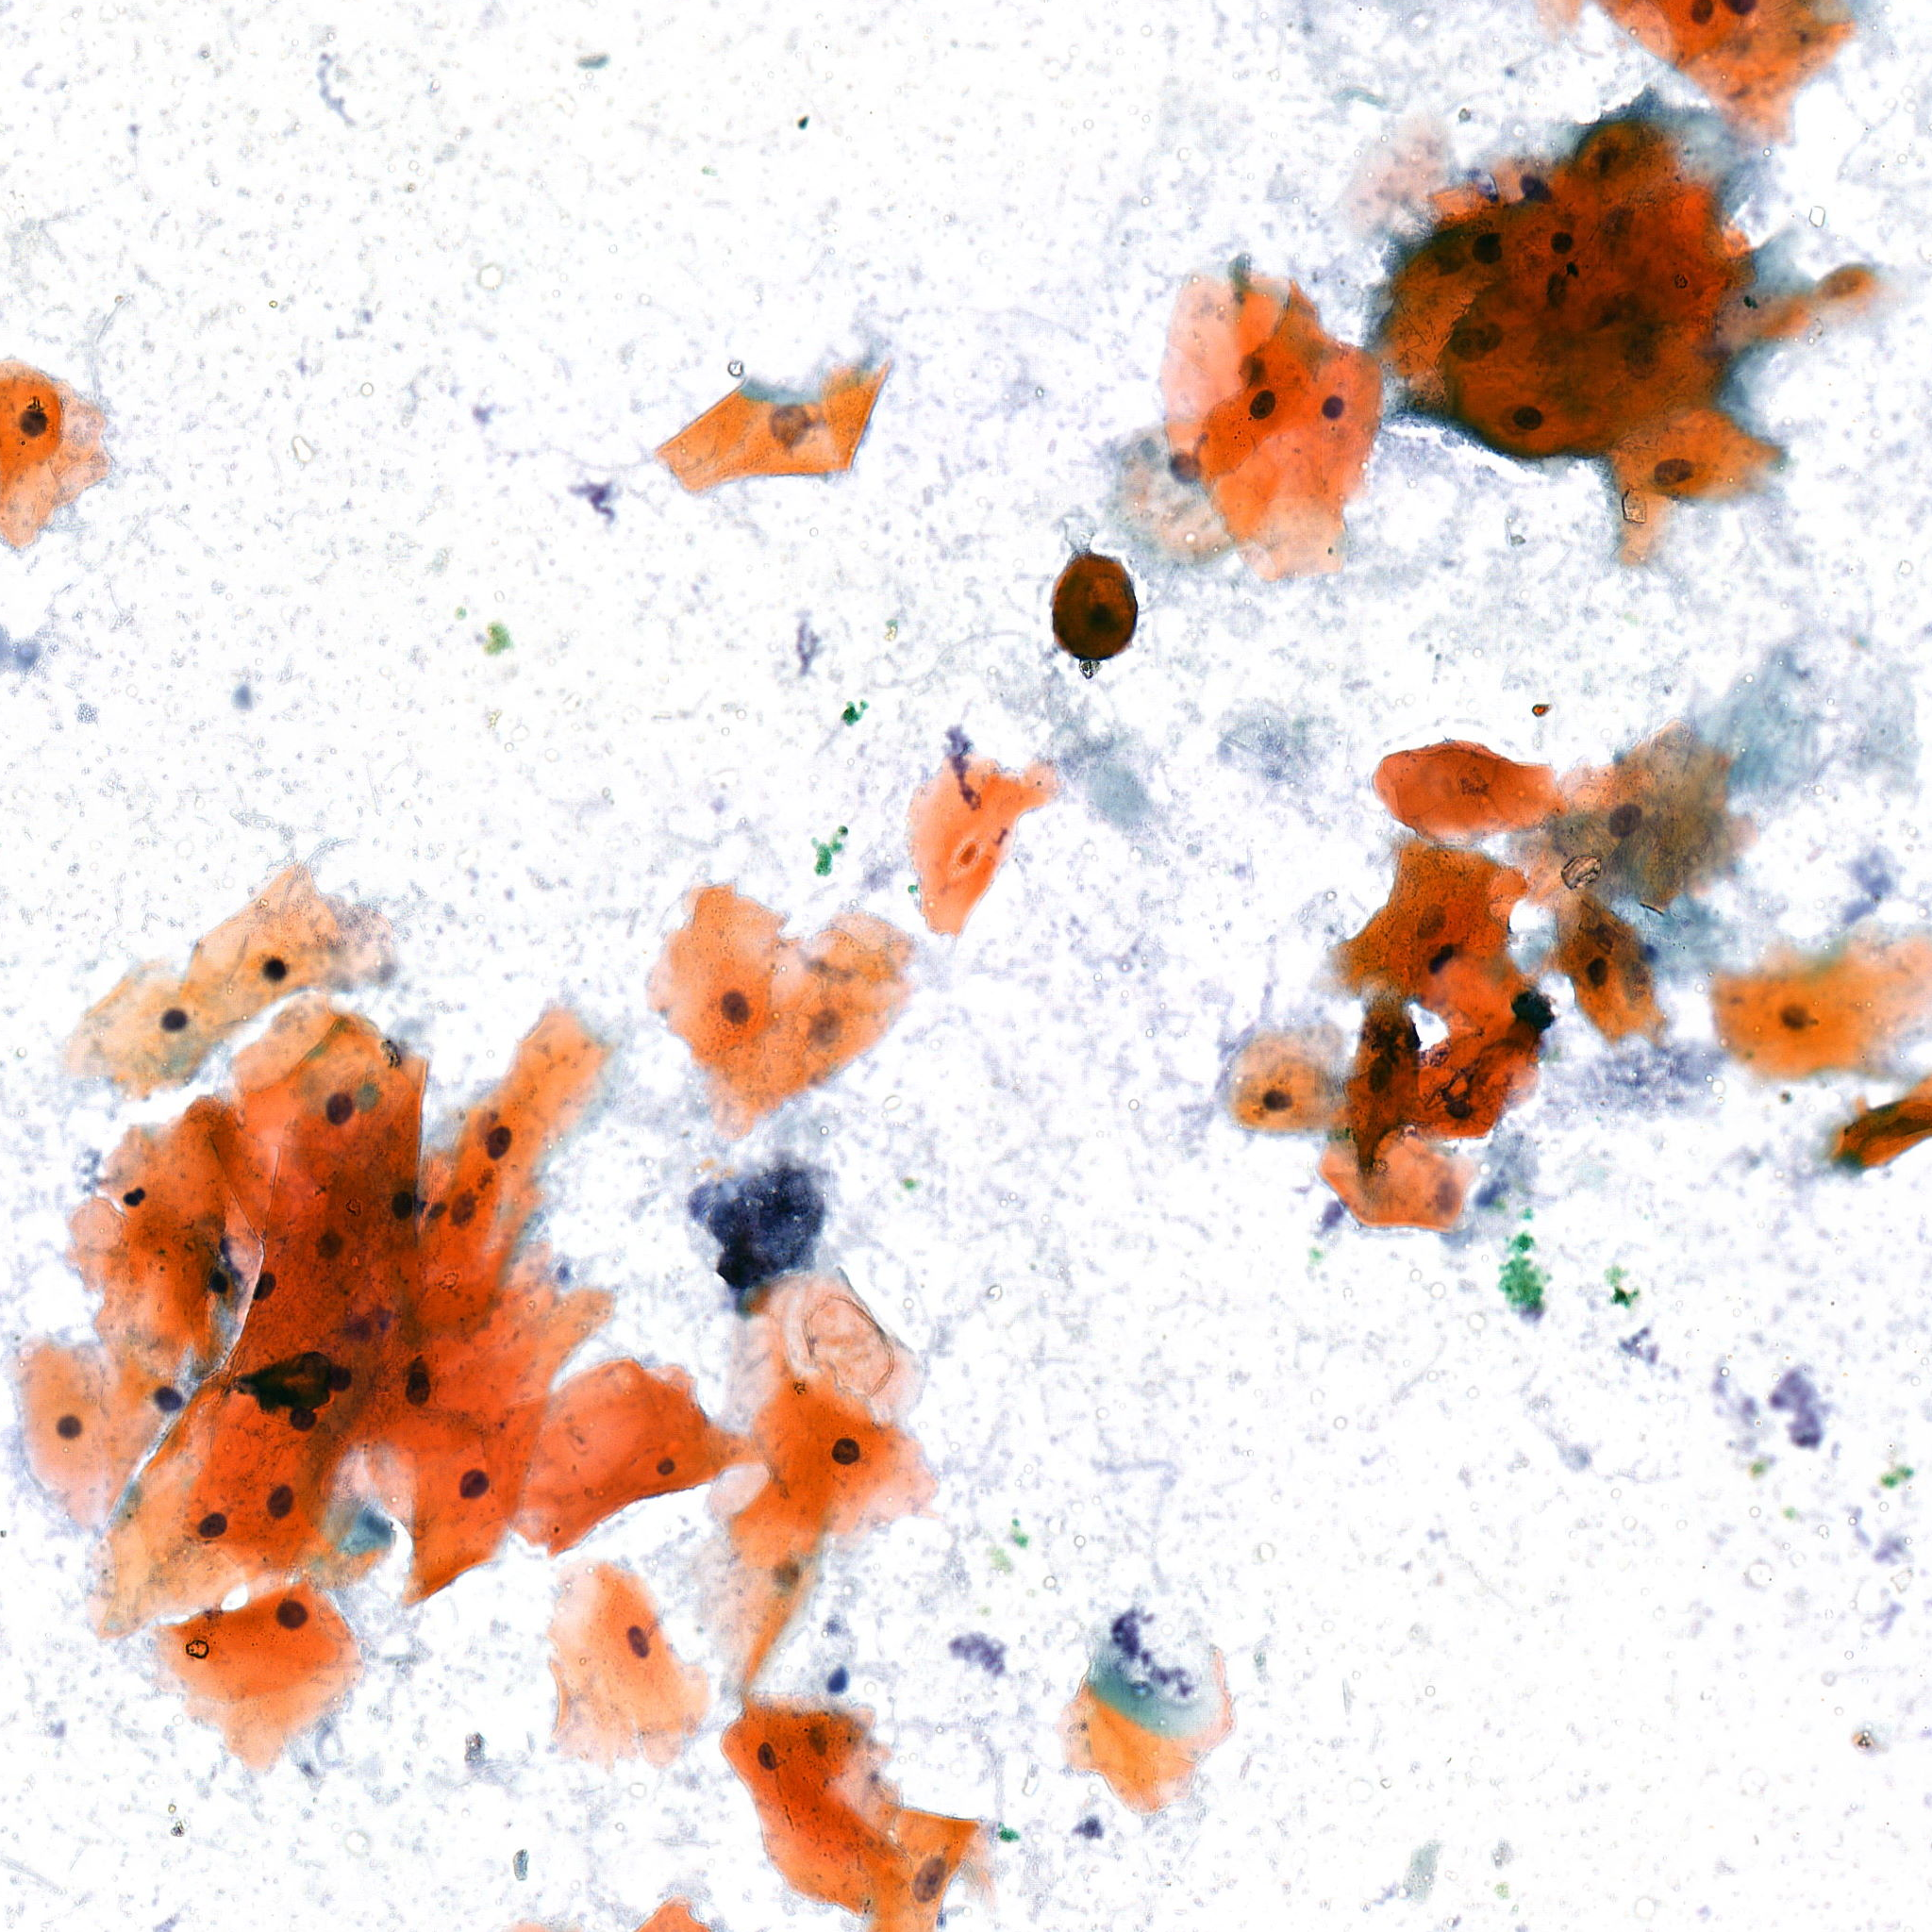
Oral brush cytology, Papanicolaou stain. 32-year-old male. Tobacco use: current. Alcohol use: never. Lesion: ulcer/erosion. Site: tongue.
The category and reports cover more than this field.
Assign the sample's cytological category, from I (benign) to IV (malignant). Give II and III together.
Category I: normal or benign squamous epithelial cells, no cytological atypia.
Original report on the patient: Normal.
Later read of this slide: NILM.
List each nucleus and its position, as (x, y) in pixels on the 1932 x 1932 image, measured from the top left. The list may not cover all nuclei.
Nuclei: (1704, 13); (1537, 189); (1488, 249); (1471, 345); (1252, 371); (1263, 404); (1332, 408); (1527, 418); (33, 424); (790, 425); (1674, 474); (1626, 820); (1433, 922); (274, 968); (1598, 972); (735, 1008); (1795, 1016); (174, 1019); (826, 1029); (1381, 1075); (1278, 1100); (340, 1109); (500, 1142); (402, 1205); (464, 1207); (329, 1243); (218, 1282); (418, 1389); (168, 1400); (68, 1427); (846, 1452); (666, 1466); (475, 1483); (280, 1502); (212, 1524); (292, 1614); (639, 1641); (767, 1756); (930, 1881)